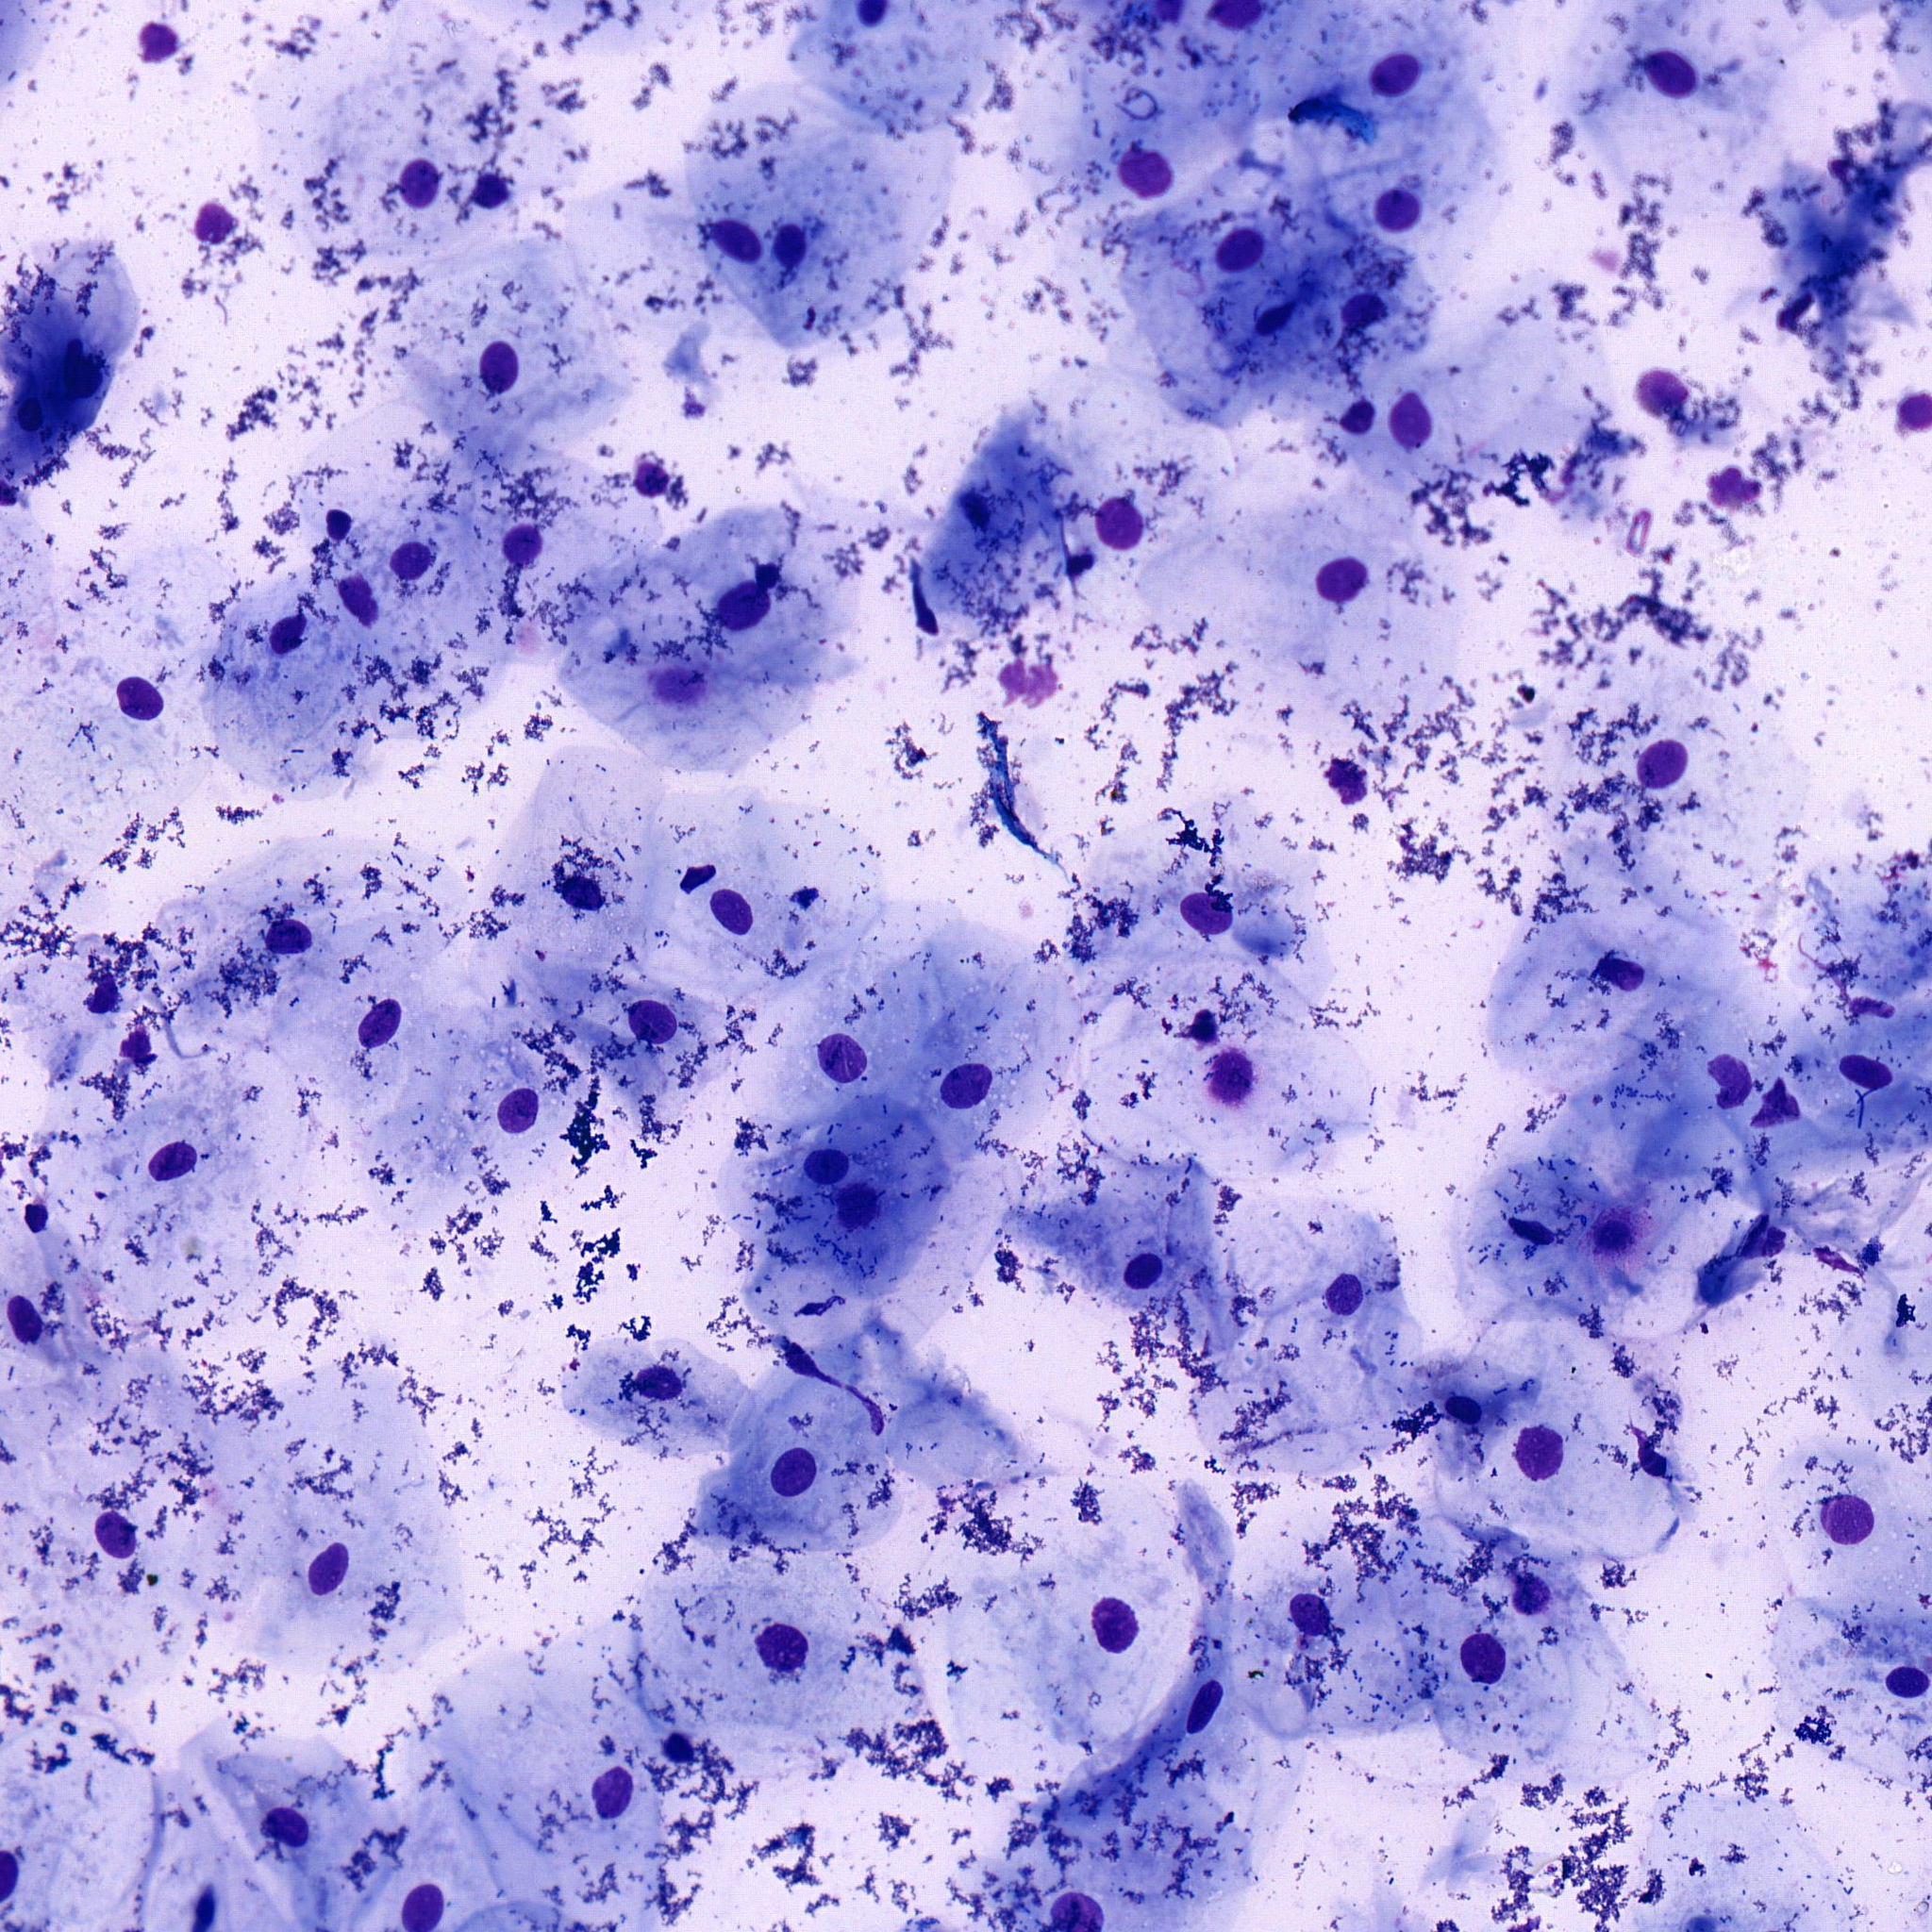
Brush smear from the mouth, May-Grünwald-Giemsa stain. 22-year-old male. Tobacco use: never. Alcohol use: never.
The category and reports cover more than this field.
Sample category I (scale I to IV): benign squamous cells without atypia.
Patient's initial cytology report: Normal.
Review of this slide: Normal.
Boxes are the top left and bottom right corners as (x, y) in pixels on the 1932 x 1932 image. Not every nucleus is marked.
Nuclei: (1153, 0), (1183, 25); (856, 0), (888, 26); (1641, 50), (1697, 97); (1371, 52), (1418, 97); (1120, 148), (1174, 200); (400, 158), (439, 208); (1374, 191), (1419, 231); (709, 220), (759, 263); (775, 224), (805, 268); (1217, 229), (1263, 274); (1340, 292), (1386, 329); (481, 341), (520, 394); (1637, 369), (1688, 419); (1897, 392), (1932, 430); (17, 396), (43, 433); (1389, 391), (1434, 449); (1706, 466), (1761, 508); (963, 491), (990, 533); (1093, 497), (1142, 550); (502, 524), (543, 567); (389, 541), (431, 580); (1314, 558), (1368, 602); (718, 582), (769, 631); (270, 614), (307, 655); (116, 677), (162, 720); (1636, 739), (1688, 789); (1324, 757), (1368, 807); (560, 877), (604, 910); (709, 890), (754, 937); (1179, 892), (1233, 936); (265, 920), (312, 956); (1596, 956), (1644, 992); (627, 998), (676, 1045); (358, 998), (403, 1049); (818, 1034), (867, 1083); (1838, 1056), (1892, 1089); (1211, 1051), (1253, 1107); (942, 1063), (993, 1108); (497, 1087), (540, 1134); (148, 1141), (197, 1182); (805, 1150), (848, 1184); (836, 1184), (877, 1229); (1507, 1218), (1554, 1244); (1124, 1253), (1162, 1291); (1324, 1274), (1364, 1315); (8, 1296), (42, 1342); (636, 1367), (682, 1398); (1443, 1395), (1481, 1424); (1514, 1426), (1563, 1481); (772, 1446), (814, 1497); (1819, 1494), (1875, 1545); (95, 1511), (136, 1558); (308, 1541), (349, 1597); (1513, 1572), (1549, 1617); (1289, 1593), (1333, 1638); (1090, 1597), (1138, 1652); (755, 1624), (807, 1671); (1460, 1632), (1507, 1684); (1885, 1665), (1930, 1698); (1187, 1679), (1224, 1734); (592, 1766), (633, 1819); (262, 1807), (308, 1846); (0, 1852), (20, 1904); (401, 1883), (446, 1932); (192, 1888), (216, 1932); (1052, 1893), (1106, 1932)